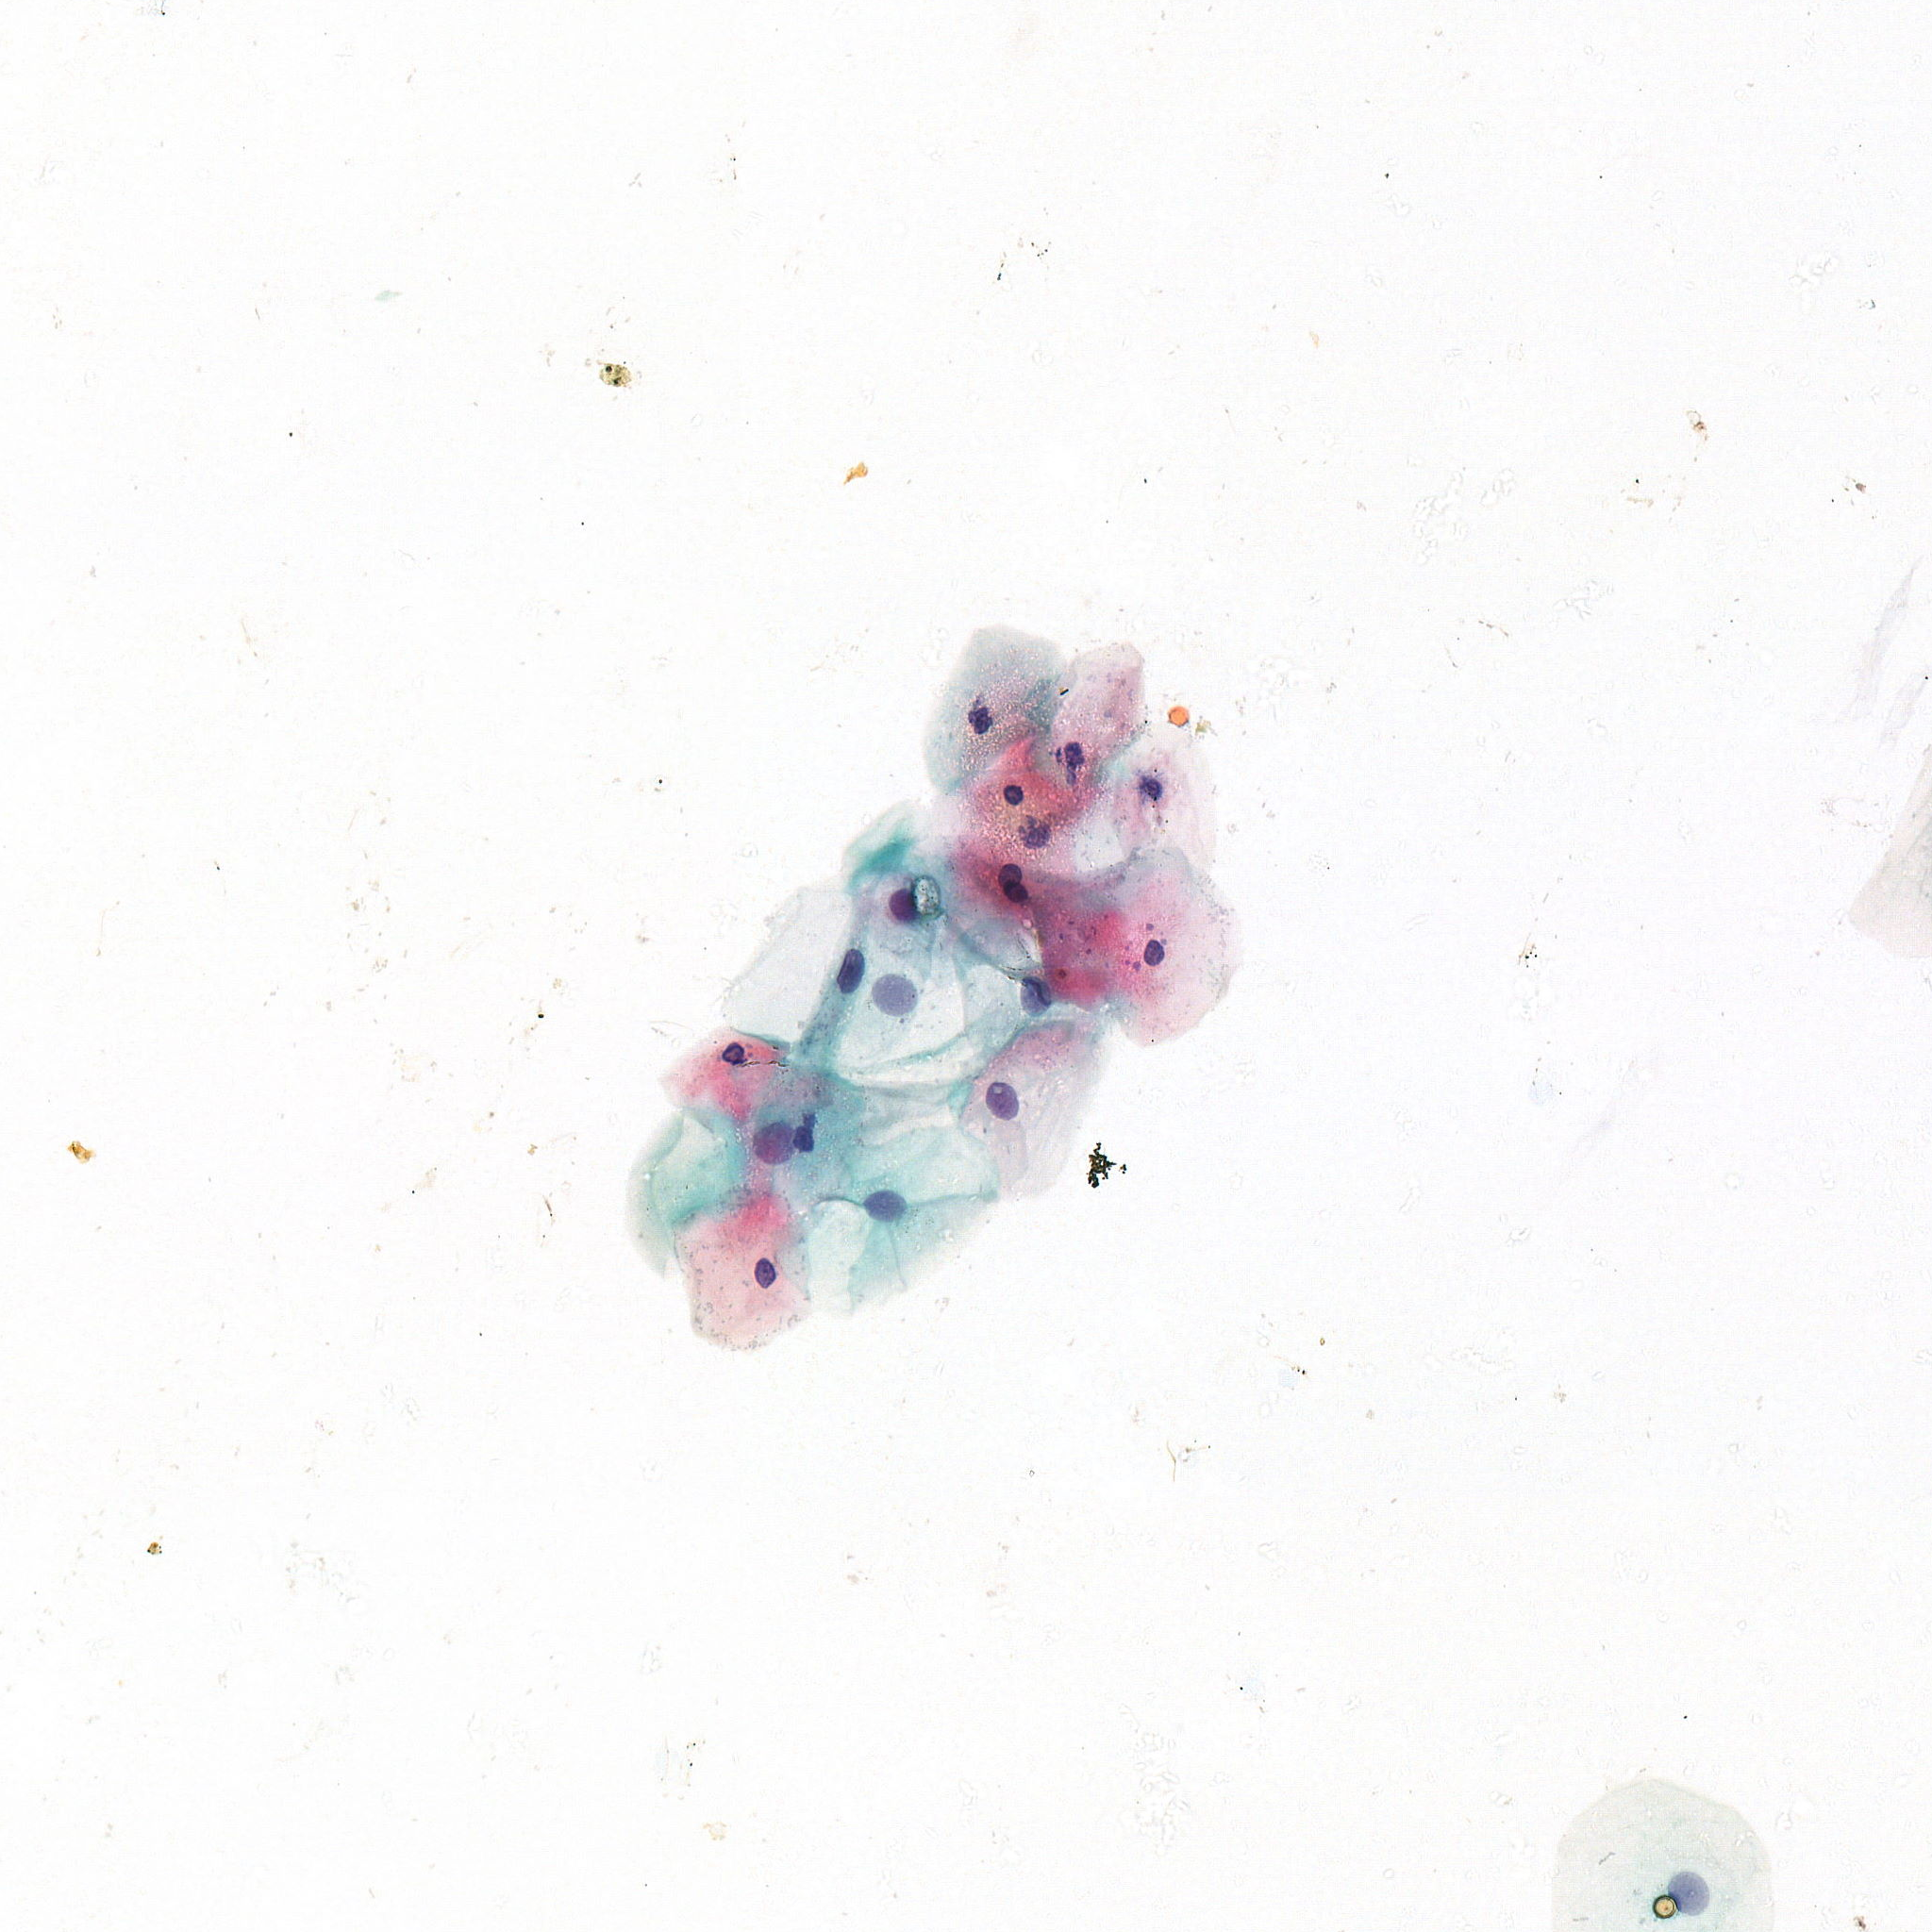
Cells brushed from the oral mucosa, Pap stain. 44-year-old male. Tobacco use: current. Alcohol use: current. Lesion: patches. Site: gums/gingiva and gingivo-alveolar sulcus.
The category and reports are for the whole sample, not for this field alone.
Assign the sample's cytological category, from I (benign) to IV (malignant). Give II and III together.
Category I: normal or benign squamous epithelial cells, no cytological atypia.
Original report on the patient: Absence of atypical or abnormal cells.
Later read of this slide: Normal.
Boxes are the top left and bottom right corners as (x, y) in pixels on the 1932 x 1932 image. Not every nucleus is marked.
Nuclei: (966, 707), (993, 736); (1057, 742), (1083, 771); (1141, 778), (1162, 799); (1004, 784), (1024, 806); (997, 863), (1022, 885); (1005, 883), (1027, 903); (890, 889), (920, 921); (1143, 941), (1165, 965); (836, 948), (866, 996); (869, 974), (917, 1015); (1019, 975), (1052, 1017); (722, 1041), (746, 1066); (985, 1083), (1020, 1121); (755, 1124), (792, 1165); (864, 1190), (907, 1224); (754, 1257), (775, 1289); (1668, 1873), (1709, 1915); (1653, 1894), (1676, 1920)